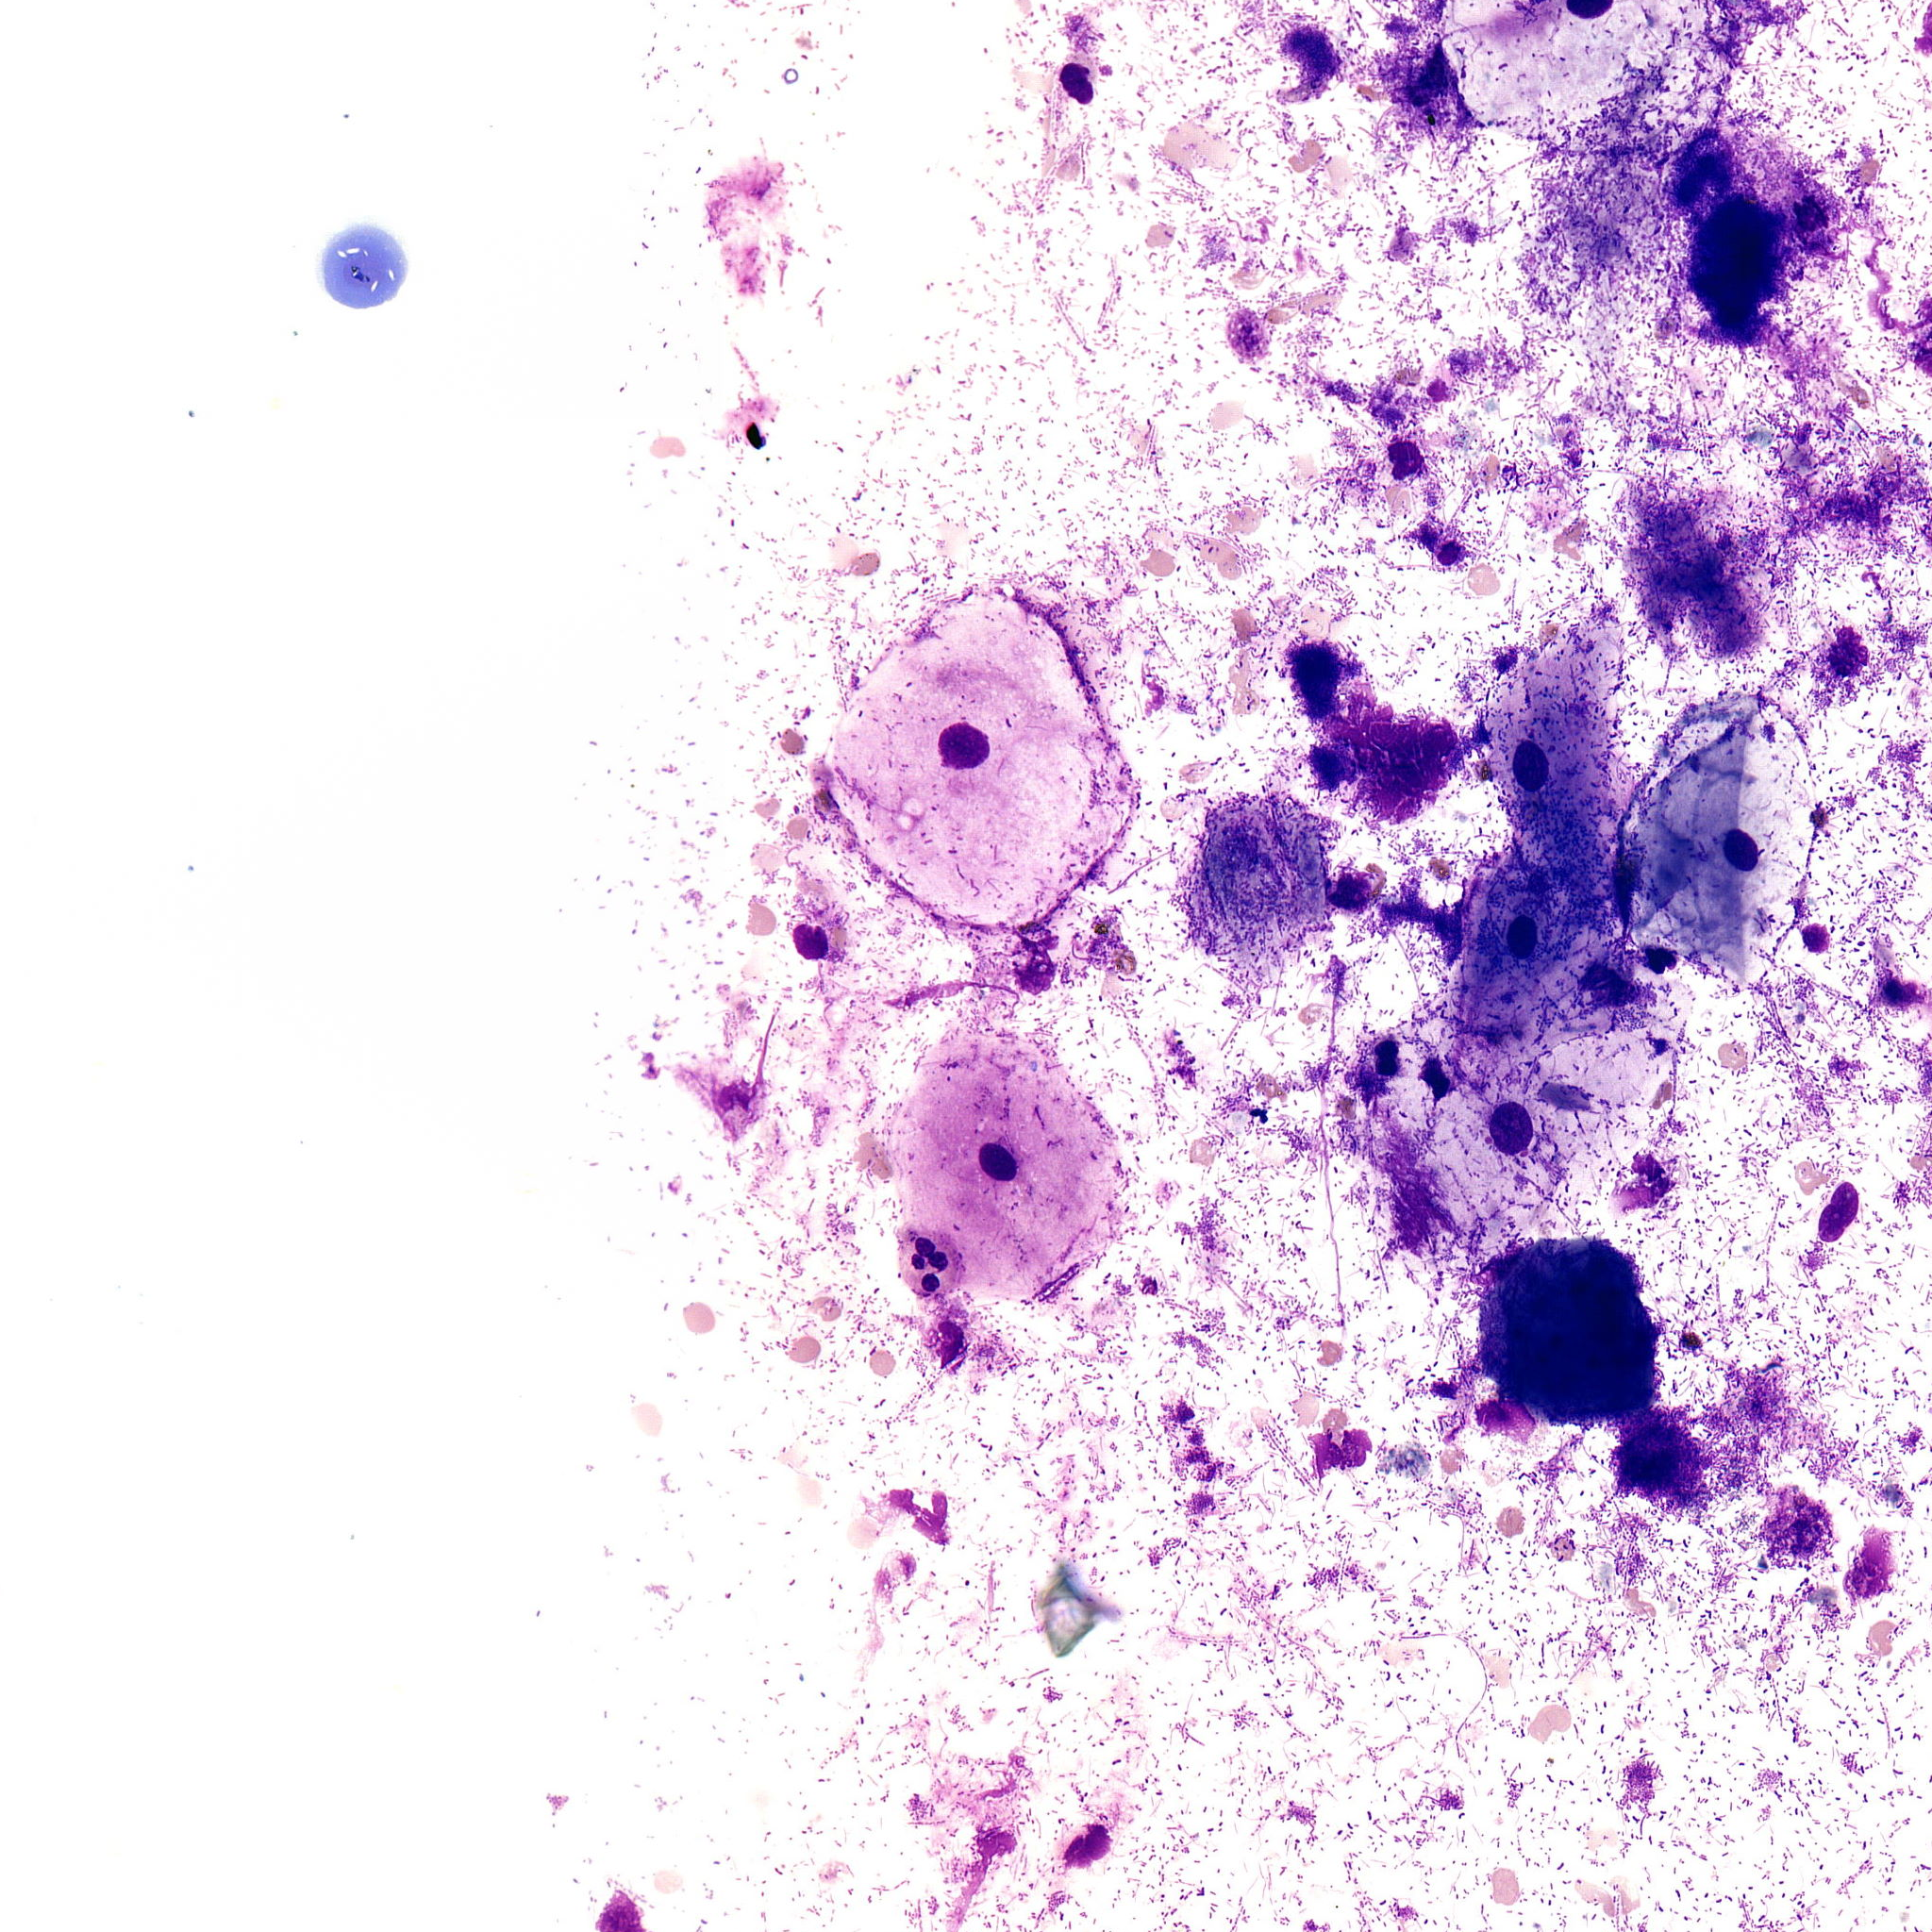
Oral brush cytology, May-Grünwald-Giemsa stain.
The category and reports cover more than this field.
Cytological category of the sample: IV of IV, malignant cells.
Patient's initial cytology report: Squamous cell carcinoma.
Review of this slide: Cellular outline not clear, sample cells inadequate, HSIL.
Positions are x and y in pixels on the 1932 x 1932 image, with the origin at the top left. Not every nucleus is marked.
Nuclei: x=1591, y=8; x=1406, y=460; x=964, y=745; x=1530, y=765; x=1740, y=849; x=1521, y=937; x=1510, y=1128; x=998, y=1161